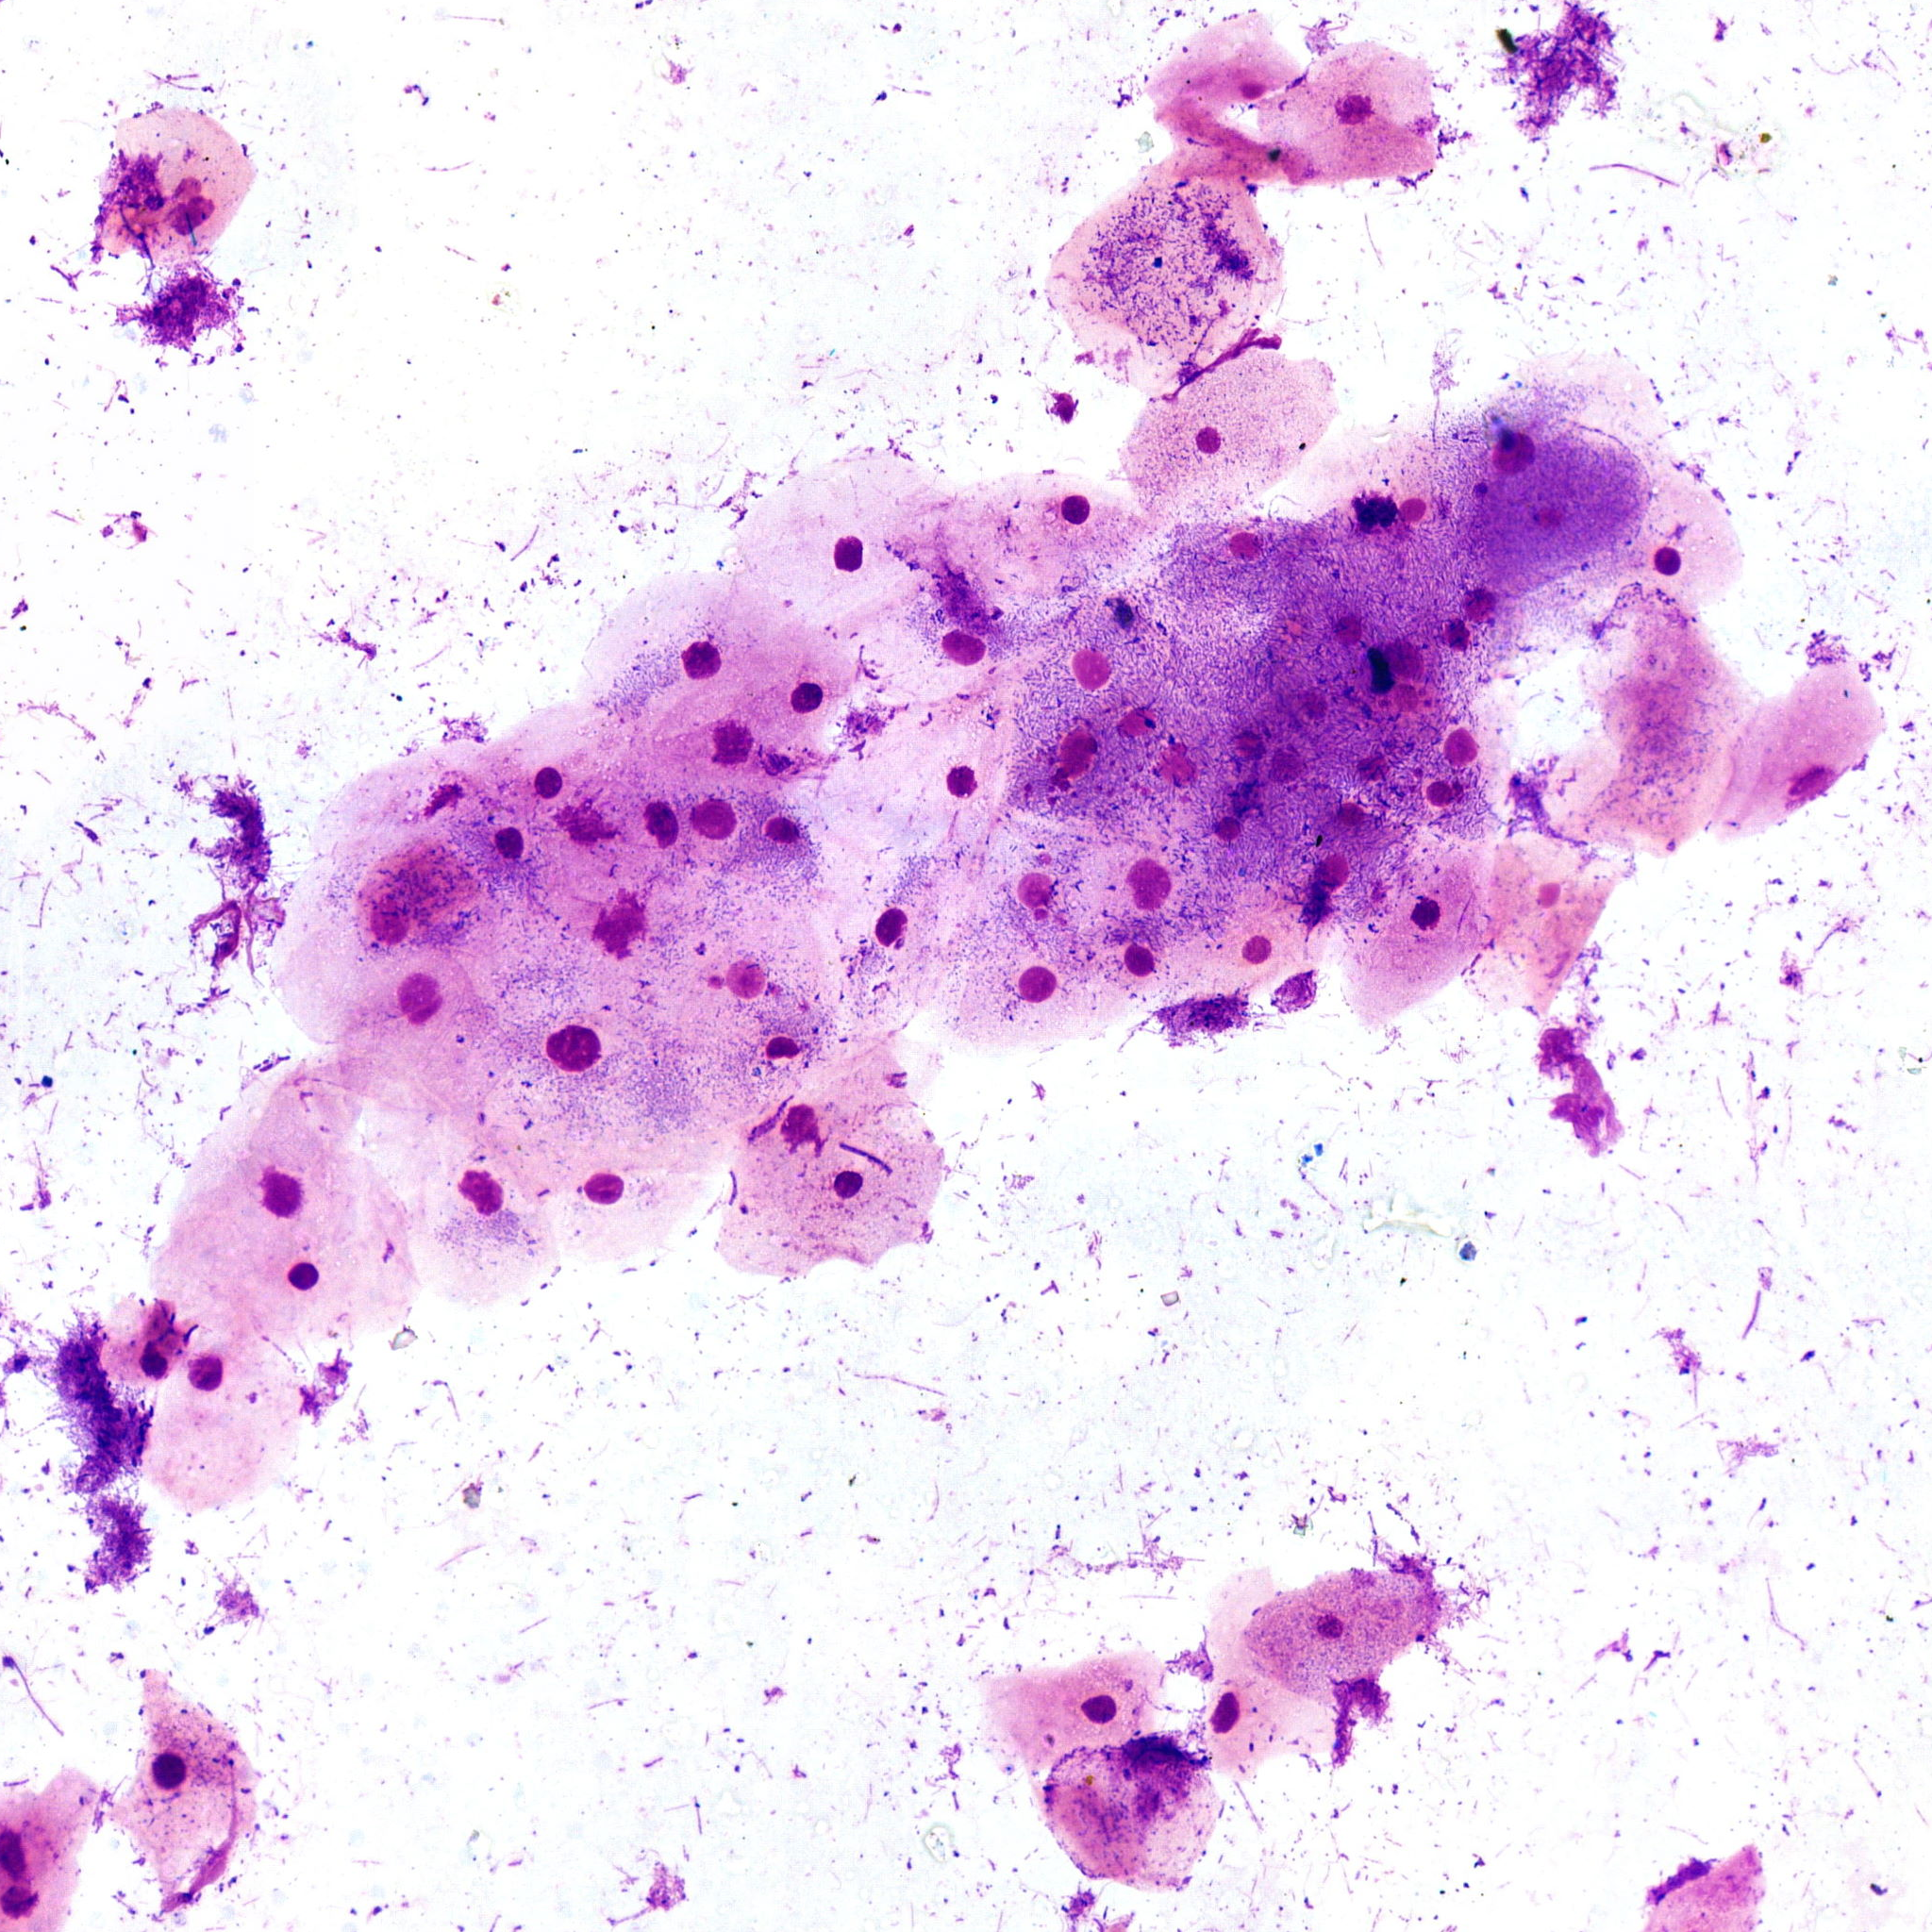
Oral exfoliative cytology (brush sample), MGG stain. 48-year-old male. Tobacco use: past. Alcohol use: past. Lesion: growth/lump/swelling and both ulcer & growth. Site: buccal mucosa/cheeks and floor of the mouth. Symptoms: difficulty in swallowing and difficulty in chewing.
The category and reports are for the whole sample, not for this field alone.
Sample category I (scale I to IV): normal or benign squamous epithelial cells, no cytological atypia.
Patient's initial cytology report: Normal.
Review of this slide: Normal, poor quality.
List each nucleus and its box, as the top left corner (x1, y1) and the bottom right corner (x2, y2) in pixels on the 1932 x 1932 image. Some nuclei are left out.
Nuclei: x1=1339, y1=95, x2=1373, y2=125; x1=1195, y1=427, x2=1220, y2=453; x1=1491, y1=435, x2=1533, y2=475; x1=1060, y1=494, x2=1090, y2=525; x1=1399, y1=499, x2=1425, y2=522; x1=1228, y1=531, x2=1262, y2=559; x1=833, y1=535, x2=862, y2=571; x1=1654, y1=545, x2=1681, y2=575; x1=1463, y1=591, x2=1494, y2=621; x1=1335, y1=617, x2=1360, y2=643; x1=941, y1=630, x2=985, y2=665; x1=680, y1=641, x2=720, y2=678; x1=1072, y1=649, x2=1109, y2=689; x1=791, y1=682, x2=822, y2=712; x1=1445, y1=728, x2=1477, y2=763; x1=1058, y1=726, x2=1093, y2=781; x1=534, y1=767, x2=561, y2=798; x1=947, y1=768, x2=977, y2=797; x1=1427, y1=782, x2=1453, y2=807; x1=1339, y1=804, x2=1363, y2=825; x1=689, y1=798, x2=736, y2=839; x1=645, y1=804, x2=677, y2=849; x1=1215, y1=817, x2=1241, y2=841; x1=762, y1=816, x2=800, y2=842; x1=494, y1=826, x2=524, y2=858; x1=1125, y1=858, x2=1171, y2=908; x1=1018, y1=873, x2=1052, y2=908; x1=1411, y1=901, x2=1439, y2=930; x1=372, y1=899, x2=407, y2=942; x1=1241, y1=936, x2=1271, y2=963; x1=726, y1=959, x2=765, y2=998; x1=1017, y1=966, x2=1057, y2=1004; x1=399, y1=974, x2=440, y2=1023; x1=765, y1=1036, x2=799, y2=1058; x1=546, y1=1025, x2=600, y2=1071; x1=782, y1=1104, x2=819, y2=1145; x1=833, y1=1171, x2=862, y2=1197; x1=583, y1=1173, x2=624, y2=1204; x1=261, y1=1170, x2=301, y2=1214; x1=459, y1=1171, x2=501, y2=1213; x1=286, y1=1261, x2=318, y2=1290; x1=187, y1=1352, x2=223, y2=1391; x1=1315, y1=1614, x2=1342, y2=1640; x1=1080, y1=1695, x2=1116, y2=1723; x1=1209, y1=1691, x2=1239, y2=1733; x1=151, y1=1753, x2=185, y2=1789